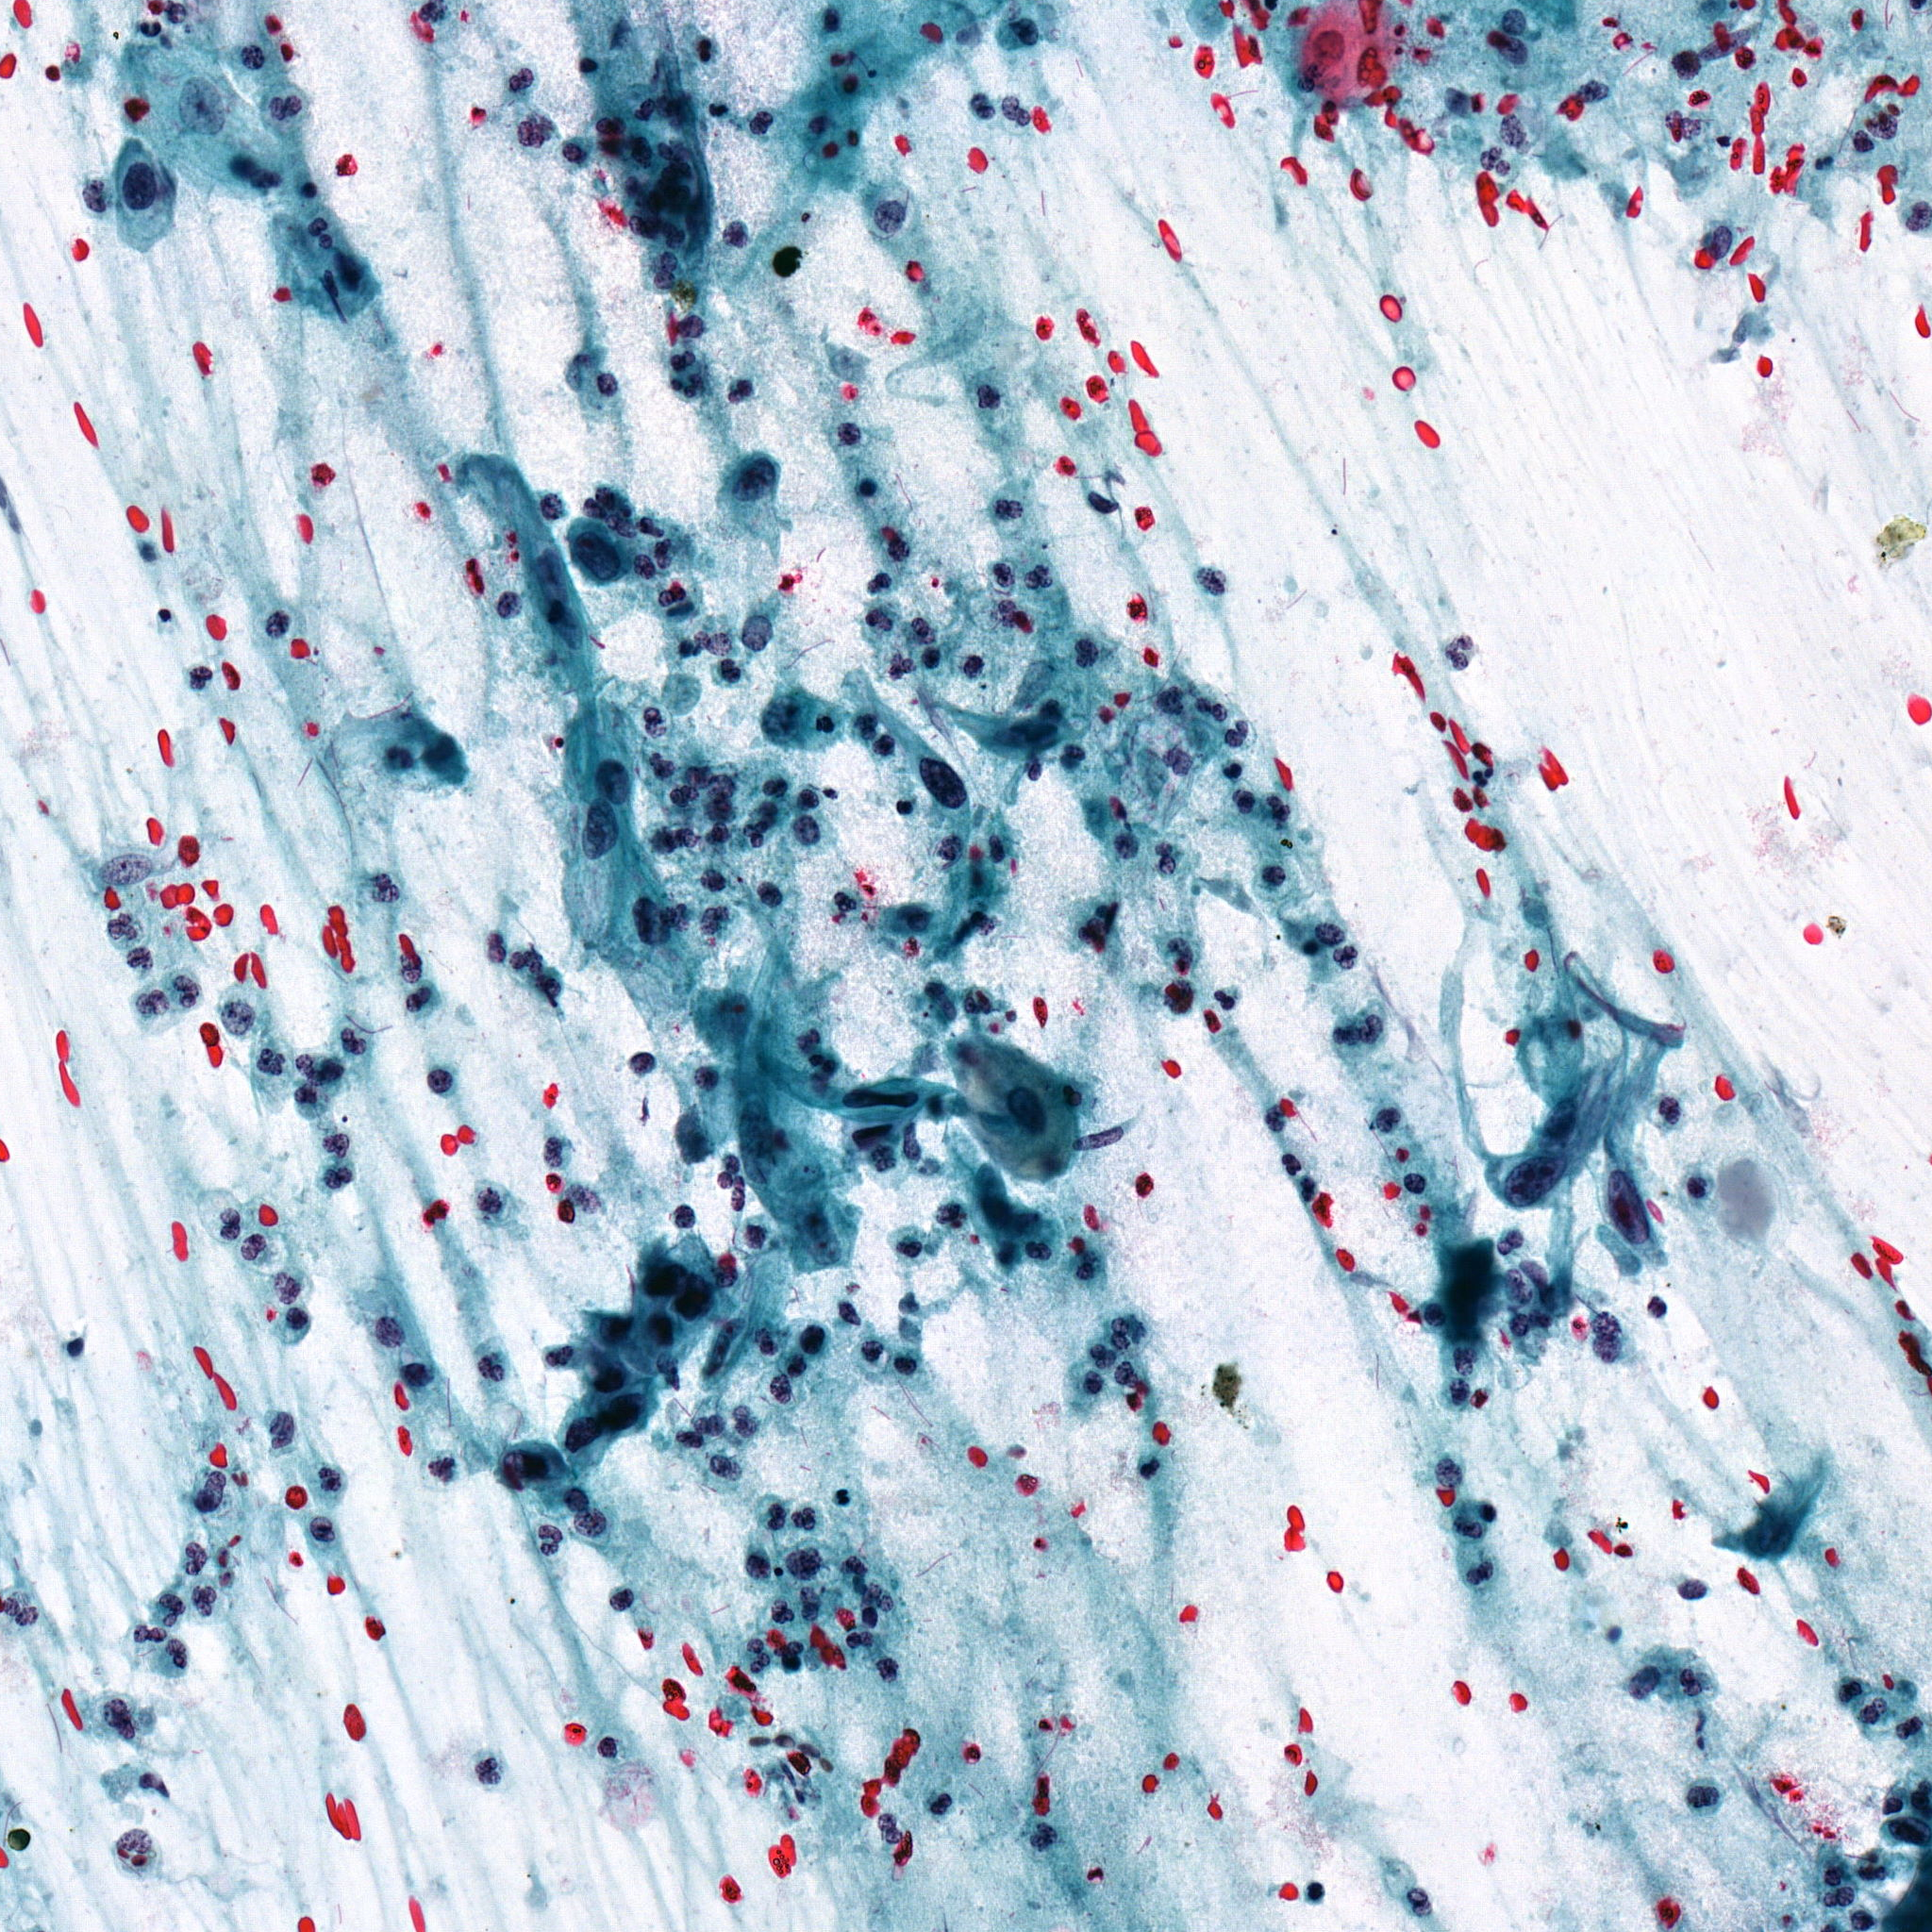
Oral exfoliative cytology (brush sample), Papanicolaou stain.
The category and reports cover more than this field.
The sample was graded category IV on a scale from I to IV: malignant cells with marked atypia.
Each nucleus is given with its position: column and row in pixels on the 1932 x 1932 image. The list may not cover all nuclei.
Nuclei: column 202, row 107; column 140, row 186; column 754, row 481; column 596, row 556; column 612, row 782; column 943, row 783; column 600, row 828; column 654, row 920; column 1025, row 1109; column 1536, row 1179; column 1628, row 1207; column 818, row 1239; column 665, row 1281; column 694, row 1298; column 660, row 1329; column 616, row 1330; column 609, row 1380; column 621, row 1412; column 583, row 1434
Patient's initial cytology report: Squamous cell carcinoma.
Review of this slide: Bizarre cells, multinucleation, notched nucleus, eosinophilic prominent nucleoli, tadpole cells are present; SCC.